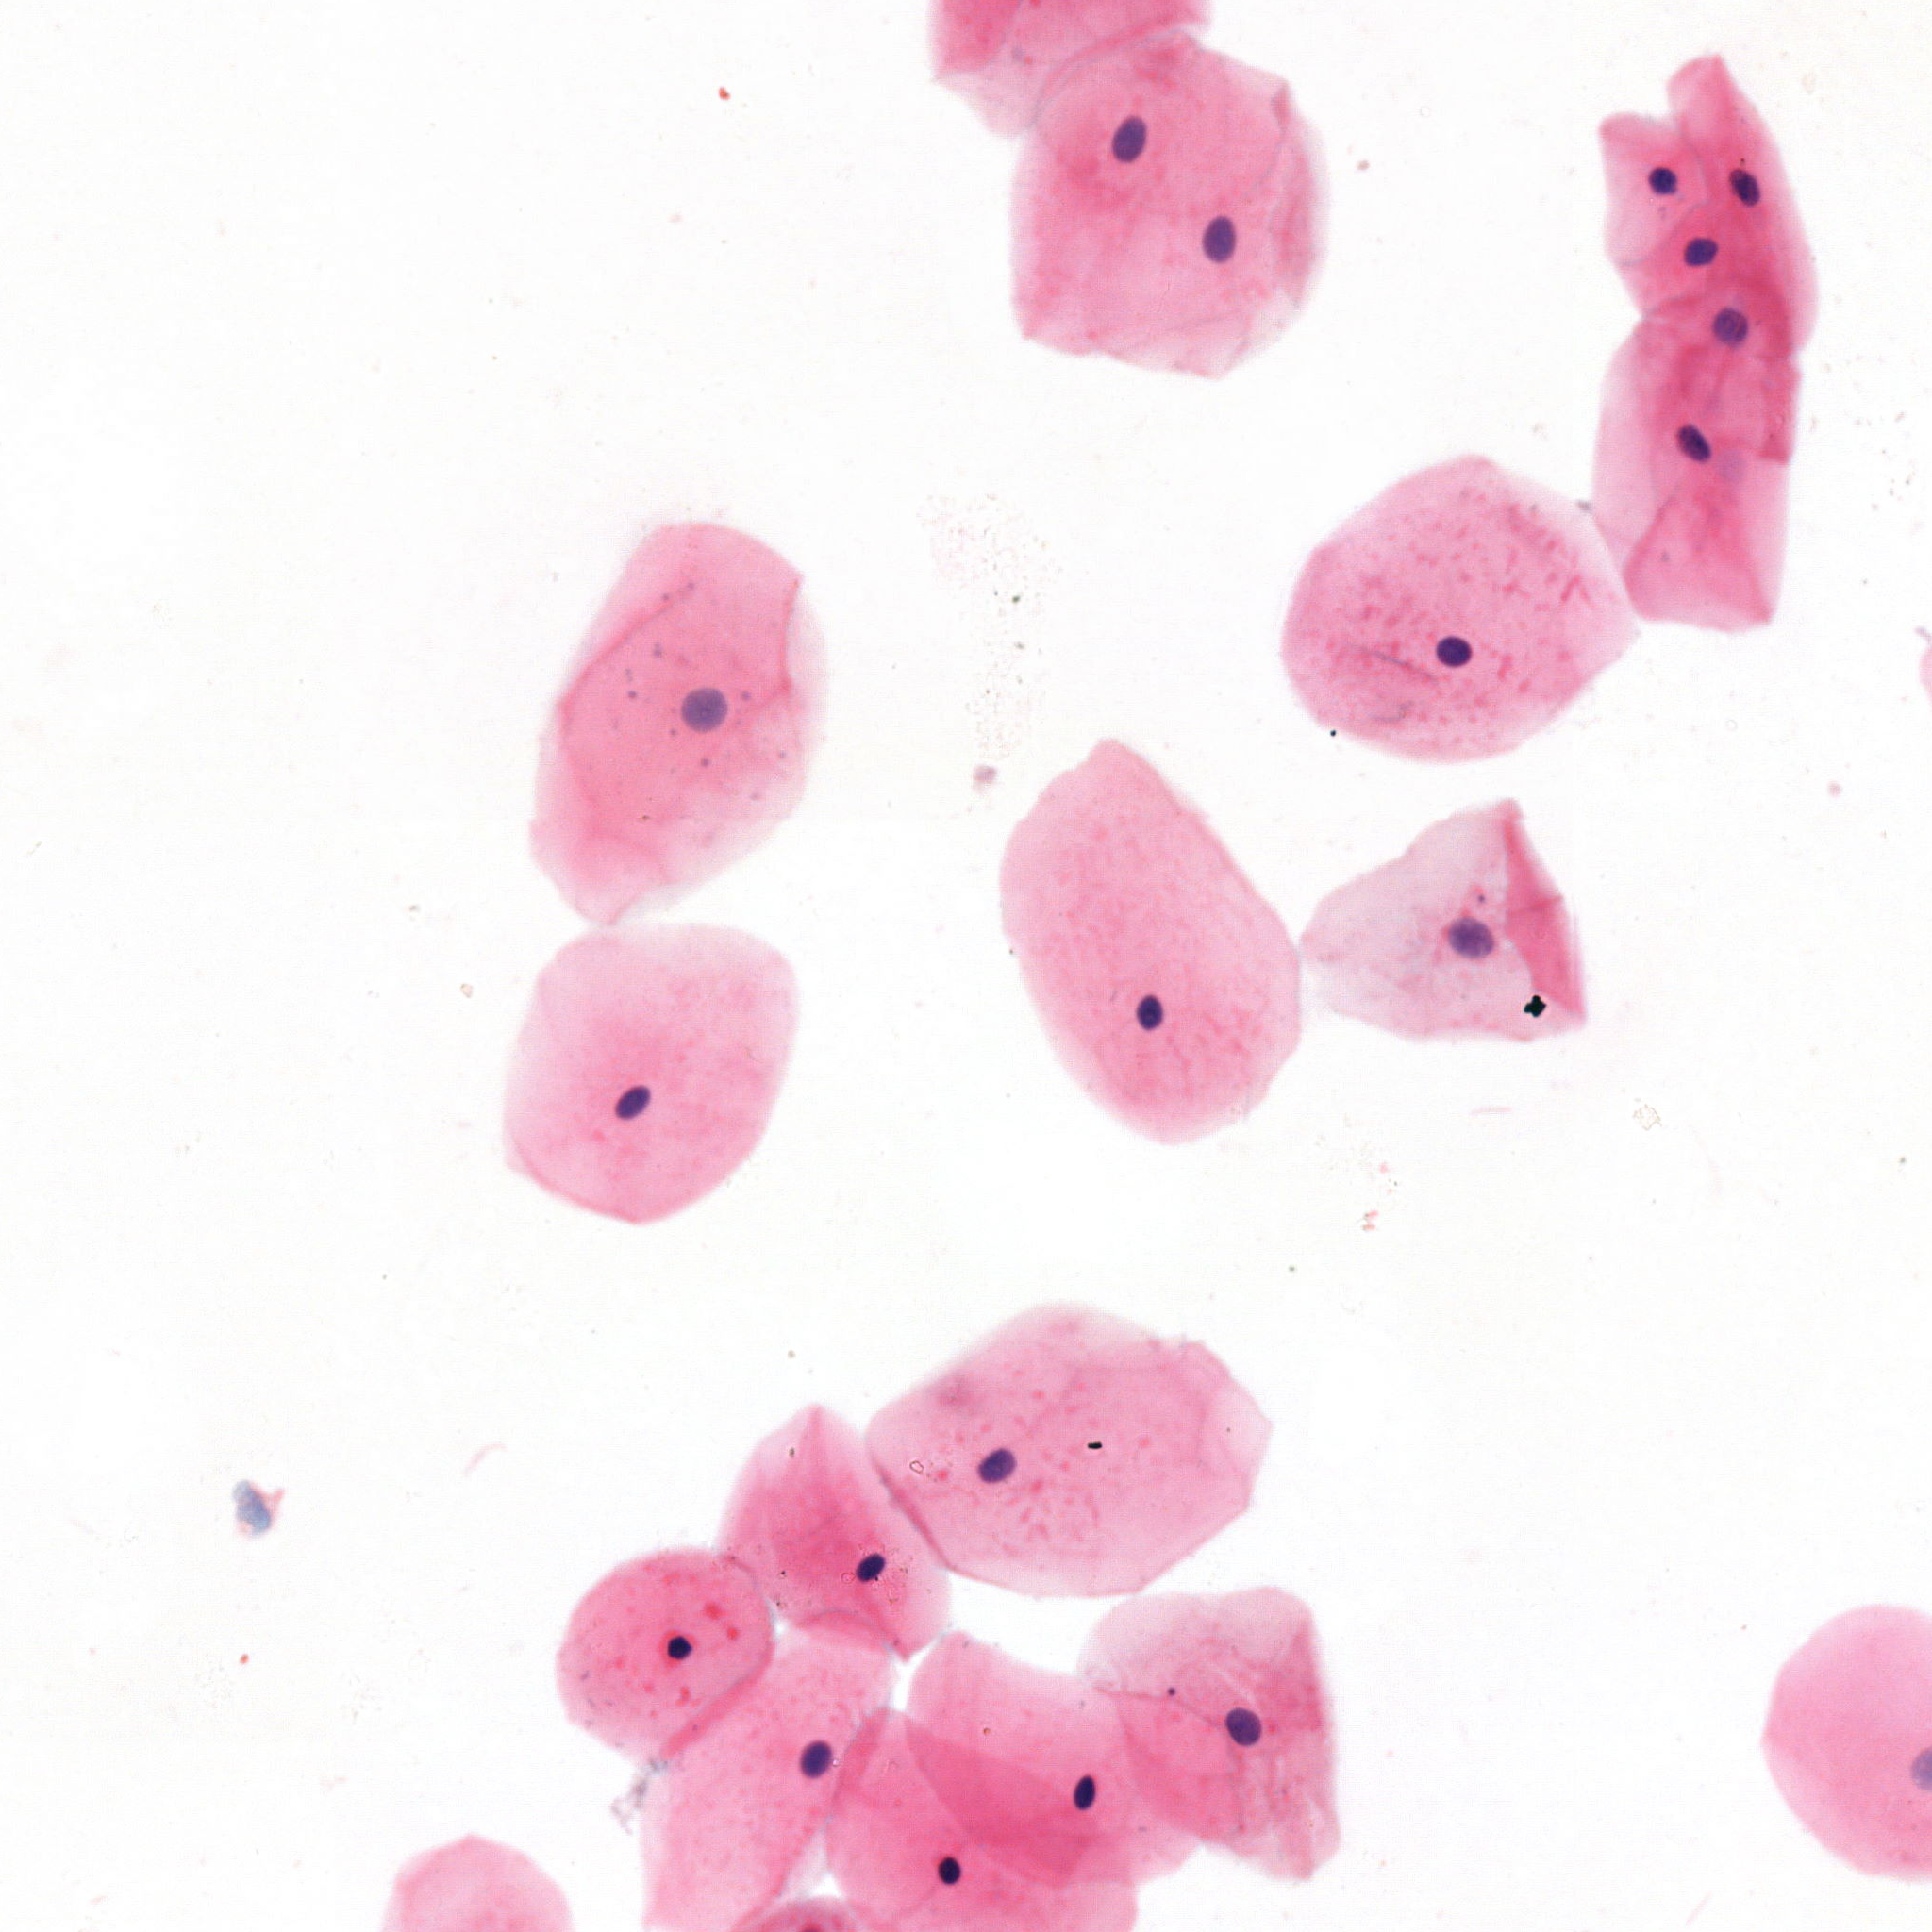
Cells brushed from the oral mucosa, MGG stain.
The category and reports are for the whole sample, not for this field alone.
Sample category I (scale I to IV): normal or benign squamous epithelial cells, no cytological atypia.
First report, for the patient: Normal.
Second report, for this slide: NILM.
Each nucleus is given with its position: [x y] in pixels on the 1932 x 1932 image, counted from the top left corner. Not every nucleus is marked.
Nuclei: [1131 140]; [1663 181]; [1744 187]; [1219 239]; [1700 251]; [1731 327]; [1694 442]; [1455 652]; [703 712]; [1470 937]; [1150 1012]; [633 1103]; [998 1465]; [870 1568]; [679 1647]; [1243 1727]; [816 1759]; [1920 1771]; [1083 1793]; [949 1871]